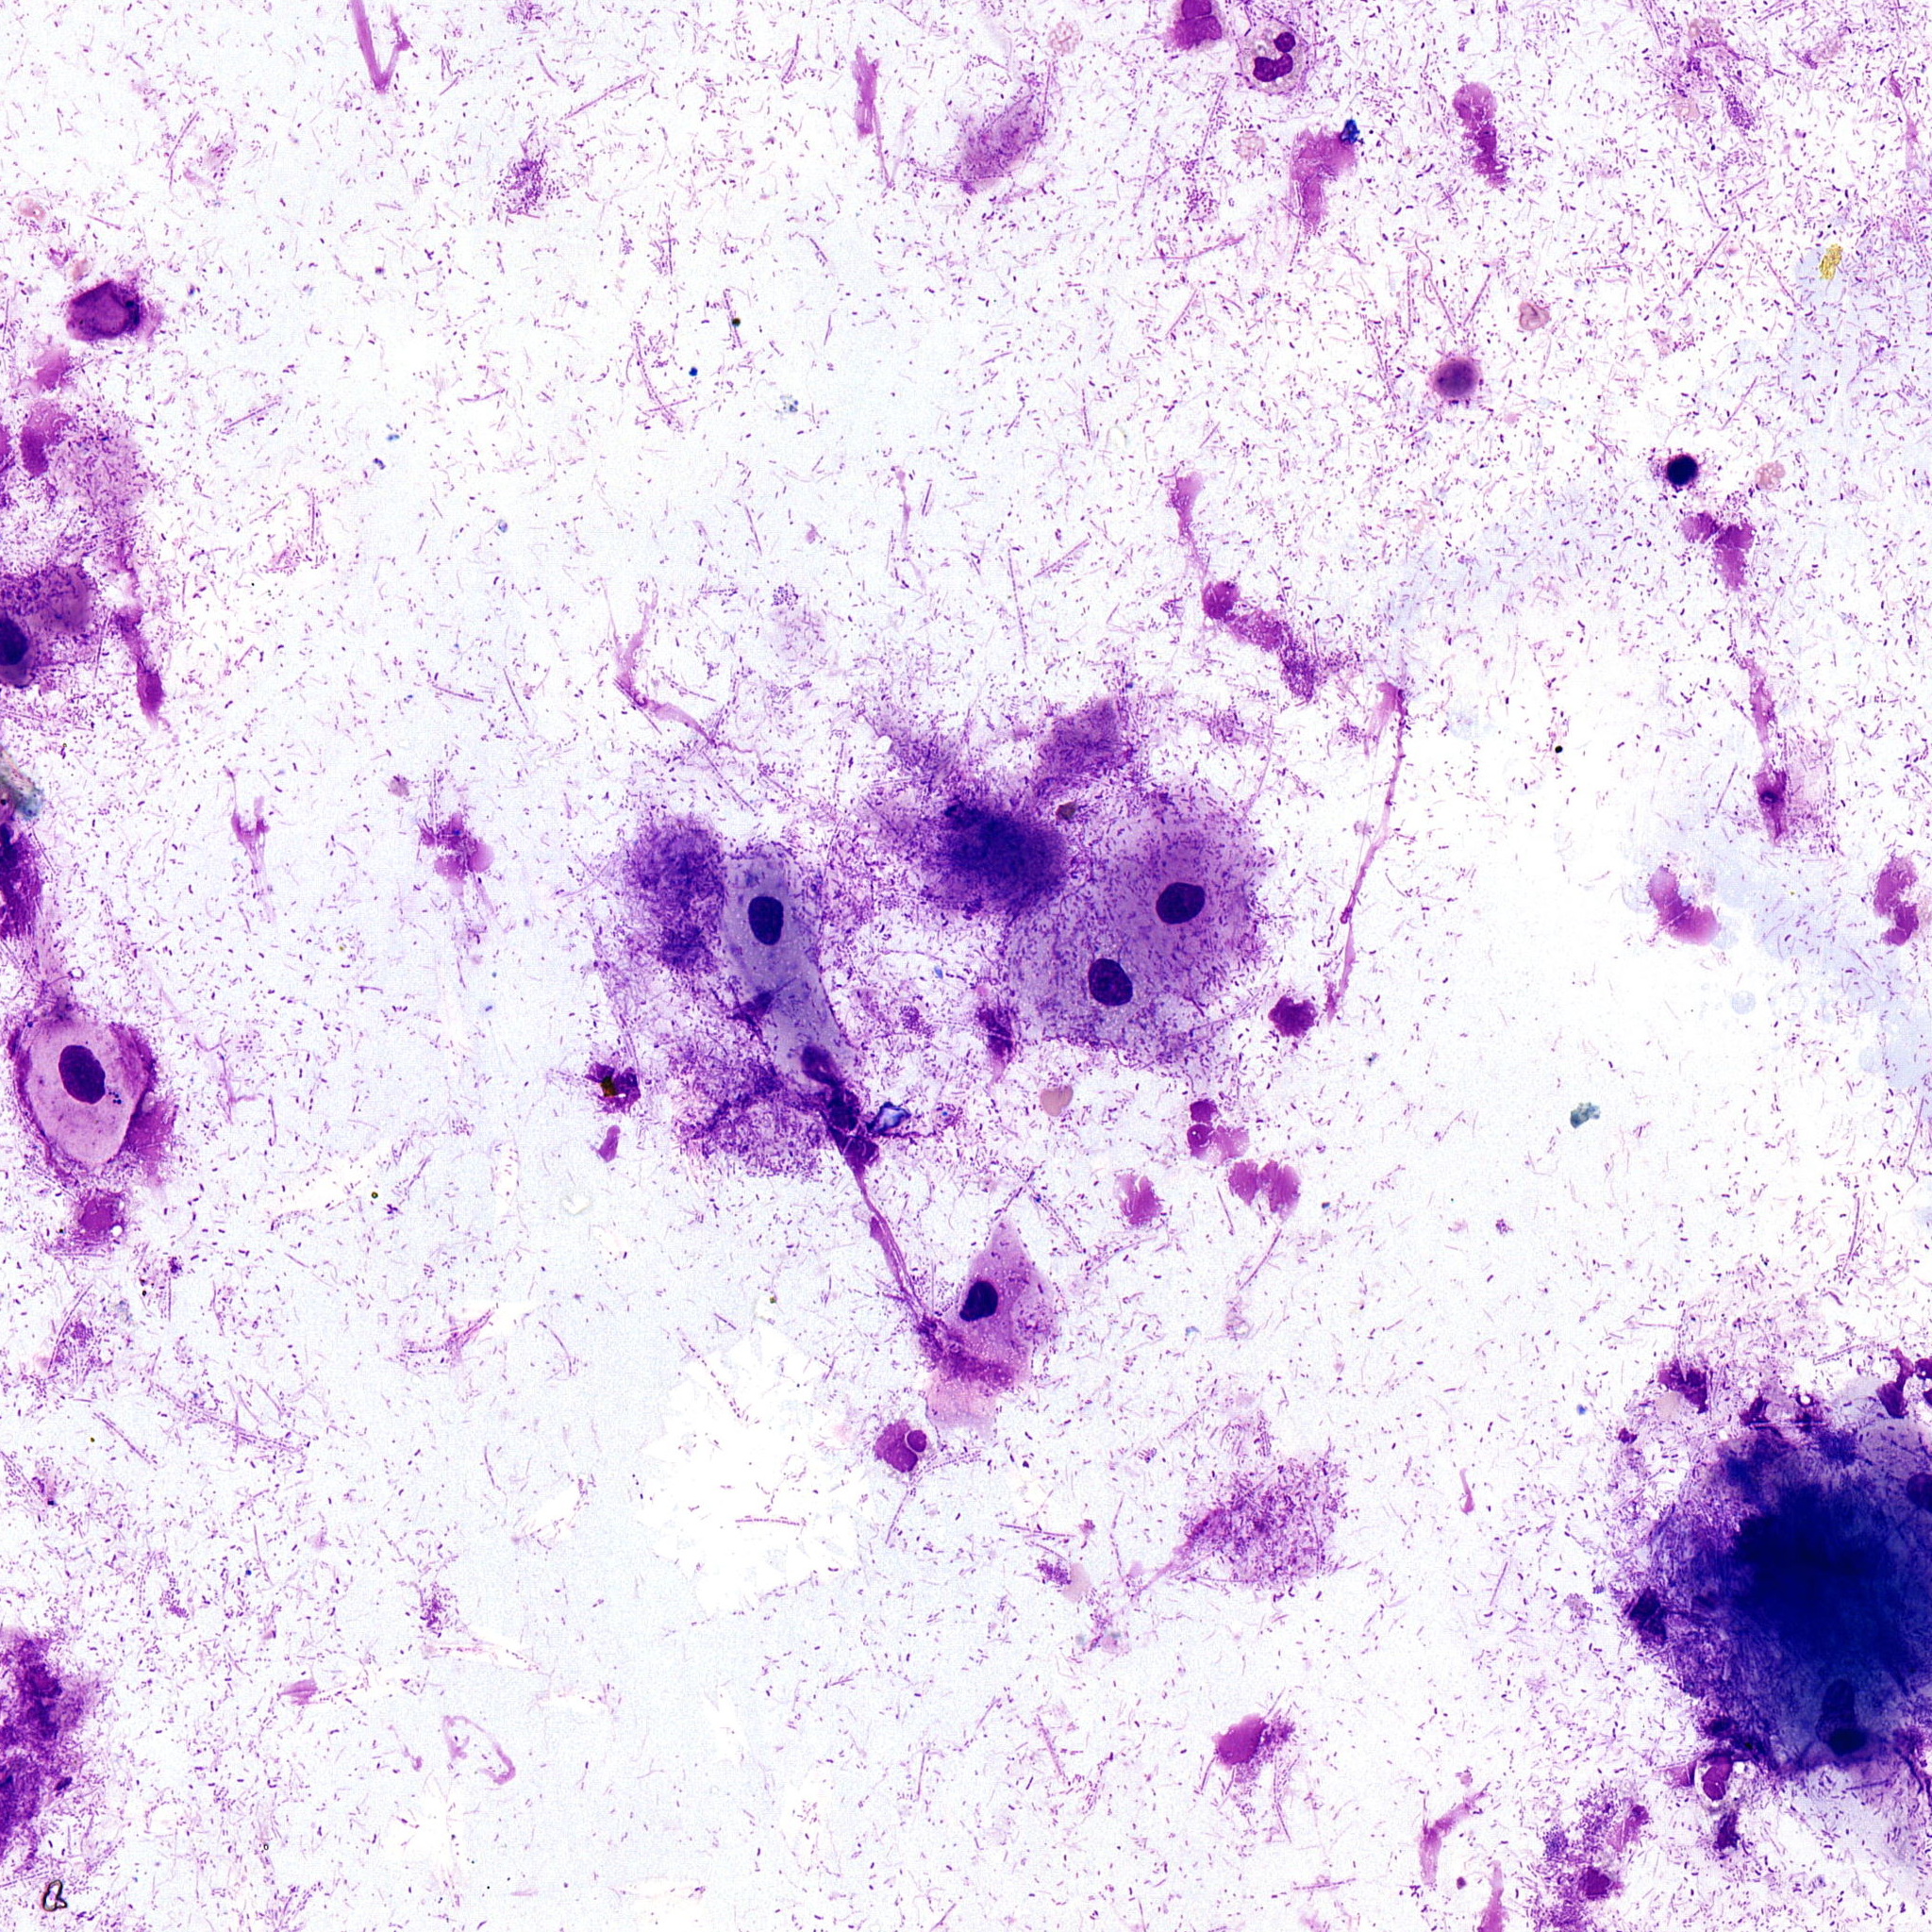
Oral brush cytology, MGG stain.
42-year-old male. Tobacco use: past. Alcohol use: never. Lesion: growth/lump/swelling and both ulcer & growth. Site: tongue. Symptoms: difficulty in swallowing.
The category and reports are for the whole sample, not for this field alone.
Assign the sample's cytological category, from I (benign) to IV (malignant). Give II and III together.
Category IV: malignant cells.
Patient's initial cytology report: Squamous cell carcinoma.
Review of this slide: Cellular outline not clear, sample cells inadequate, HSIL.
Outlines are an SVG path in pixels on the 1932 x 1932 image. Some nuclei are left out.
- d="M0 621V665H13L25 654V636L12 620L2 619Z": nucleus
- d="M1157 902V914L1160 918L1168 924H1179L1190 920L1198 912L1204 905V893L1196 885L1174 882L1160 894Z": nucleus
- d="M748 908L750 928L756 938L761 943H775L780 939L783 923L782 905L774 897H762L754 898L750 902Z": nucleus
- d="M1090 969L1091 993L1103 1005L1124 1004L1132 996V987L1124 974L1113 960L1101 959Z": nucleus
- d="M58 1057L62 1080L69 1091L77 1100L83 1103H93L102 1099L105 1093L104 1073L92 1051L77 1043H72L66 1046Z": nucleus
- d="M960 1311V1319L963 1322L974 1321L988 1314L994 1313L997 1307V1292L993 1286L987 1281L974 1283L968 1293L967 1303Z": nucleus
- d="M1906 1482L1907 1492L1914 1497L1922 1508L1932 1507V1479L1929 1476H1912Z": nucleus
- d="M1821 1698L1822 1712L1832 1720H1841L1853 1709L1852 1692L1844 1681L1834 1682Z": nucleus